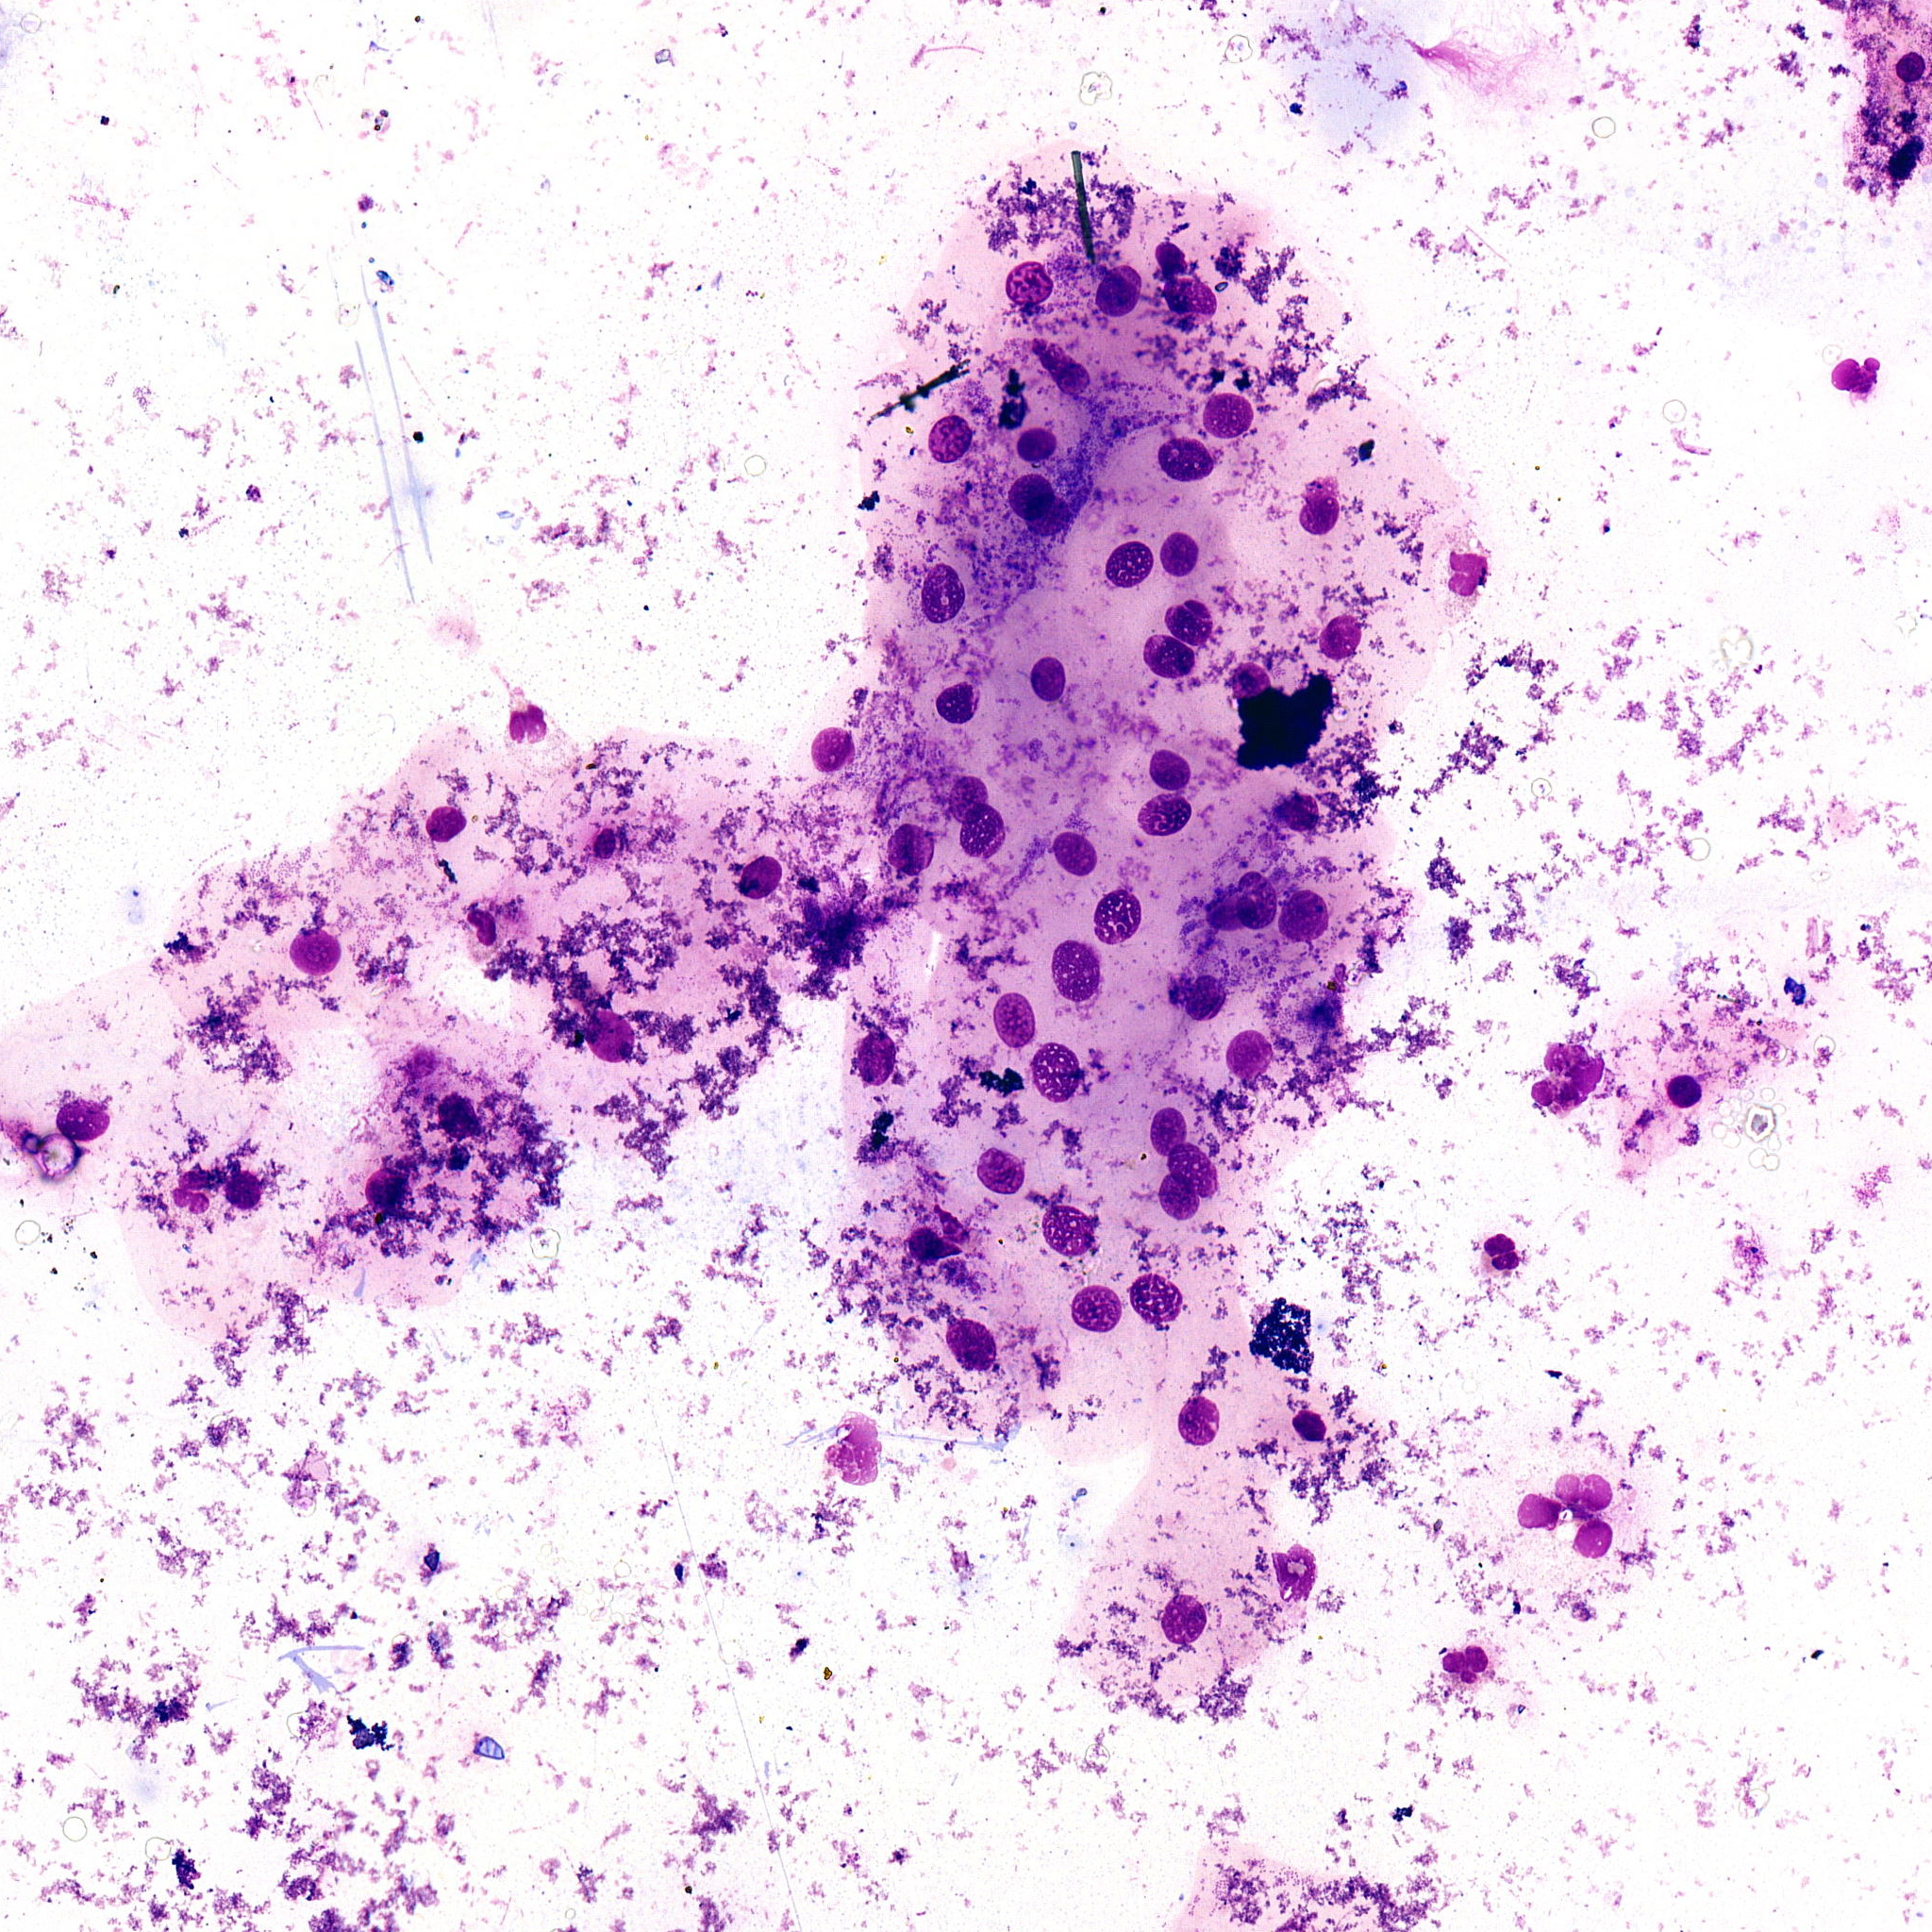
Oral exfoliative cytology (brush sample), May-Grünwald-Giemsa stain.
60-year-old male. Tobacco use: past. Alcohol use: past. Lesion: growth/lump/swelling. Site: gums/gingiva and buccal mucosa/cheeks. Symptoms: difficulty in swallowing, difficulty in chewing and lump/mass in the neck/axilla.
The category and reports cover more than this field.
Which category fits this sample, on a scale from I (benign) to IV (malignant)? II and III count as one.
Category II or III: changes from mild to suspicious, short of a definite malignant diagnosis.
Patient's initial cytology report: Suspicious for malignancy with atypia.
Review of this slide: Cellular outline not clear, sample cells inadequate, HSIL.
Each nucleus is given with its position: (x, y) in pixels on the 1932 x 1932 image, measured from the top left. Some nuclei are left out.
Nuclei: (1029, 285); (1118, 290); (1191, 299); (1228, 416); (950, 439); (1036, 445); (1185, 459); (1030, 497); (1320, 513); (1178, 554); (1129, 564); (943, 593); (1188, 623); (1341, 637); (1169, 656); (1048, 678); (957, 702); (1169, 769); (969, 797); (1164, 814); (446, 824); (982, 831); (605, 843); (911, 850); (1074, 853); (758, 877); (1256, 900); (1117, 916); (1304, 916); (315, 951); (1075, 970); (1206, 997); (1014, 1020); (608, 1035); (1249, 1055); (877, 1059); (1055, 1073); (83, 1121); (1167, 1132); (1000, 1170); (243, 1191); (387, 1191); (1179, 1198); (1070, 1230); (1156, 1299); (1096, 1308); (971, 1345); (1199, 1420); (1183, 1619)